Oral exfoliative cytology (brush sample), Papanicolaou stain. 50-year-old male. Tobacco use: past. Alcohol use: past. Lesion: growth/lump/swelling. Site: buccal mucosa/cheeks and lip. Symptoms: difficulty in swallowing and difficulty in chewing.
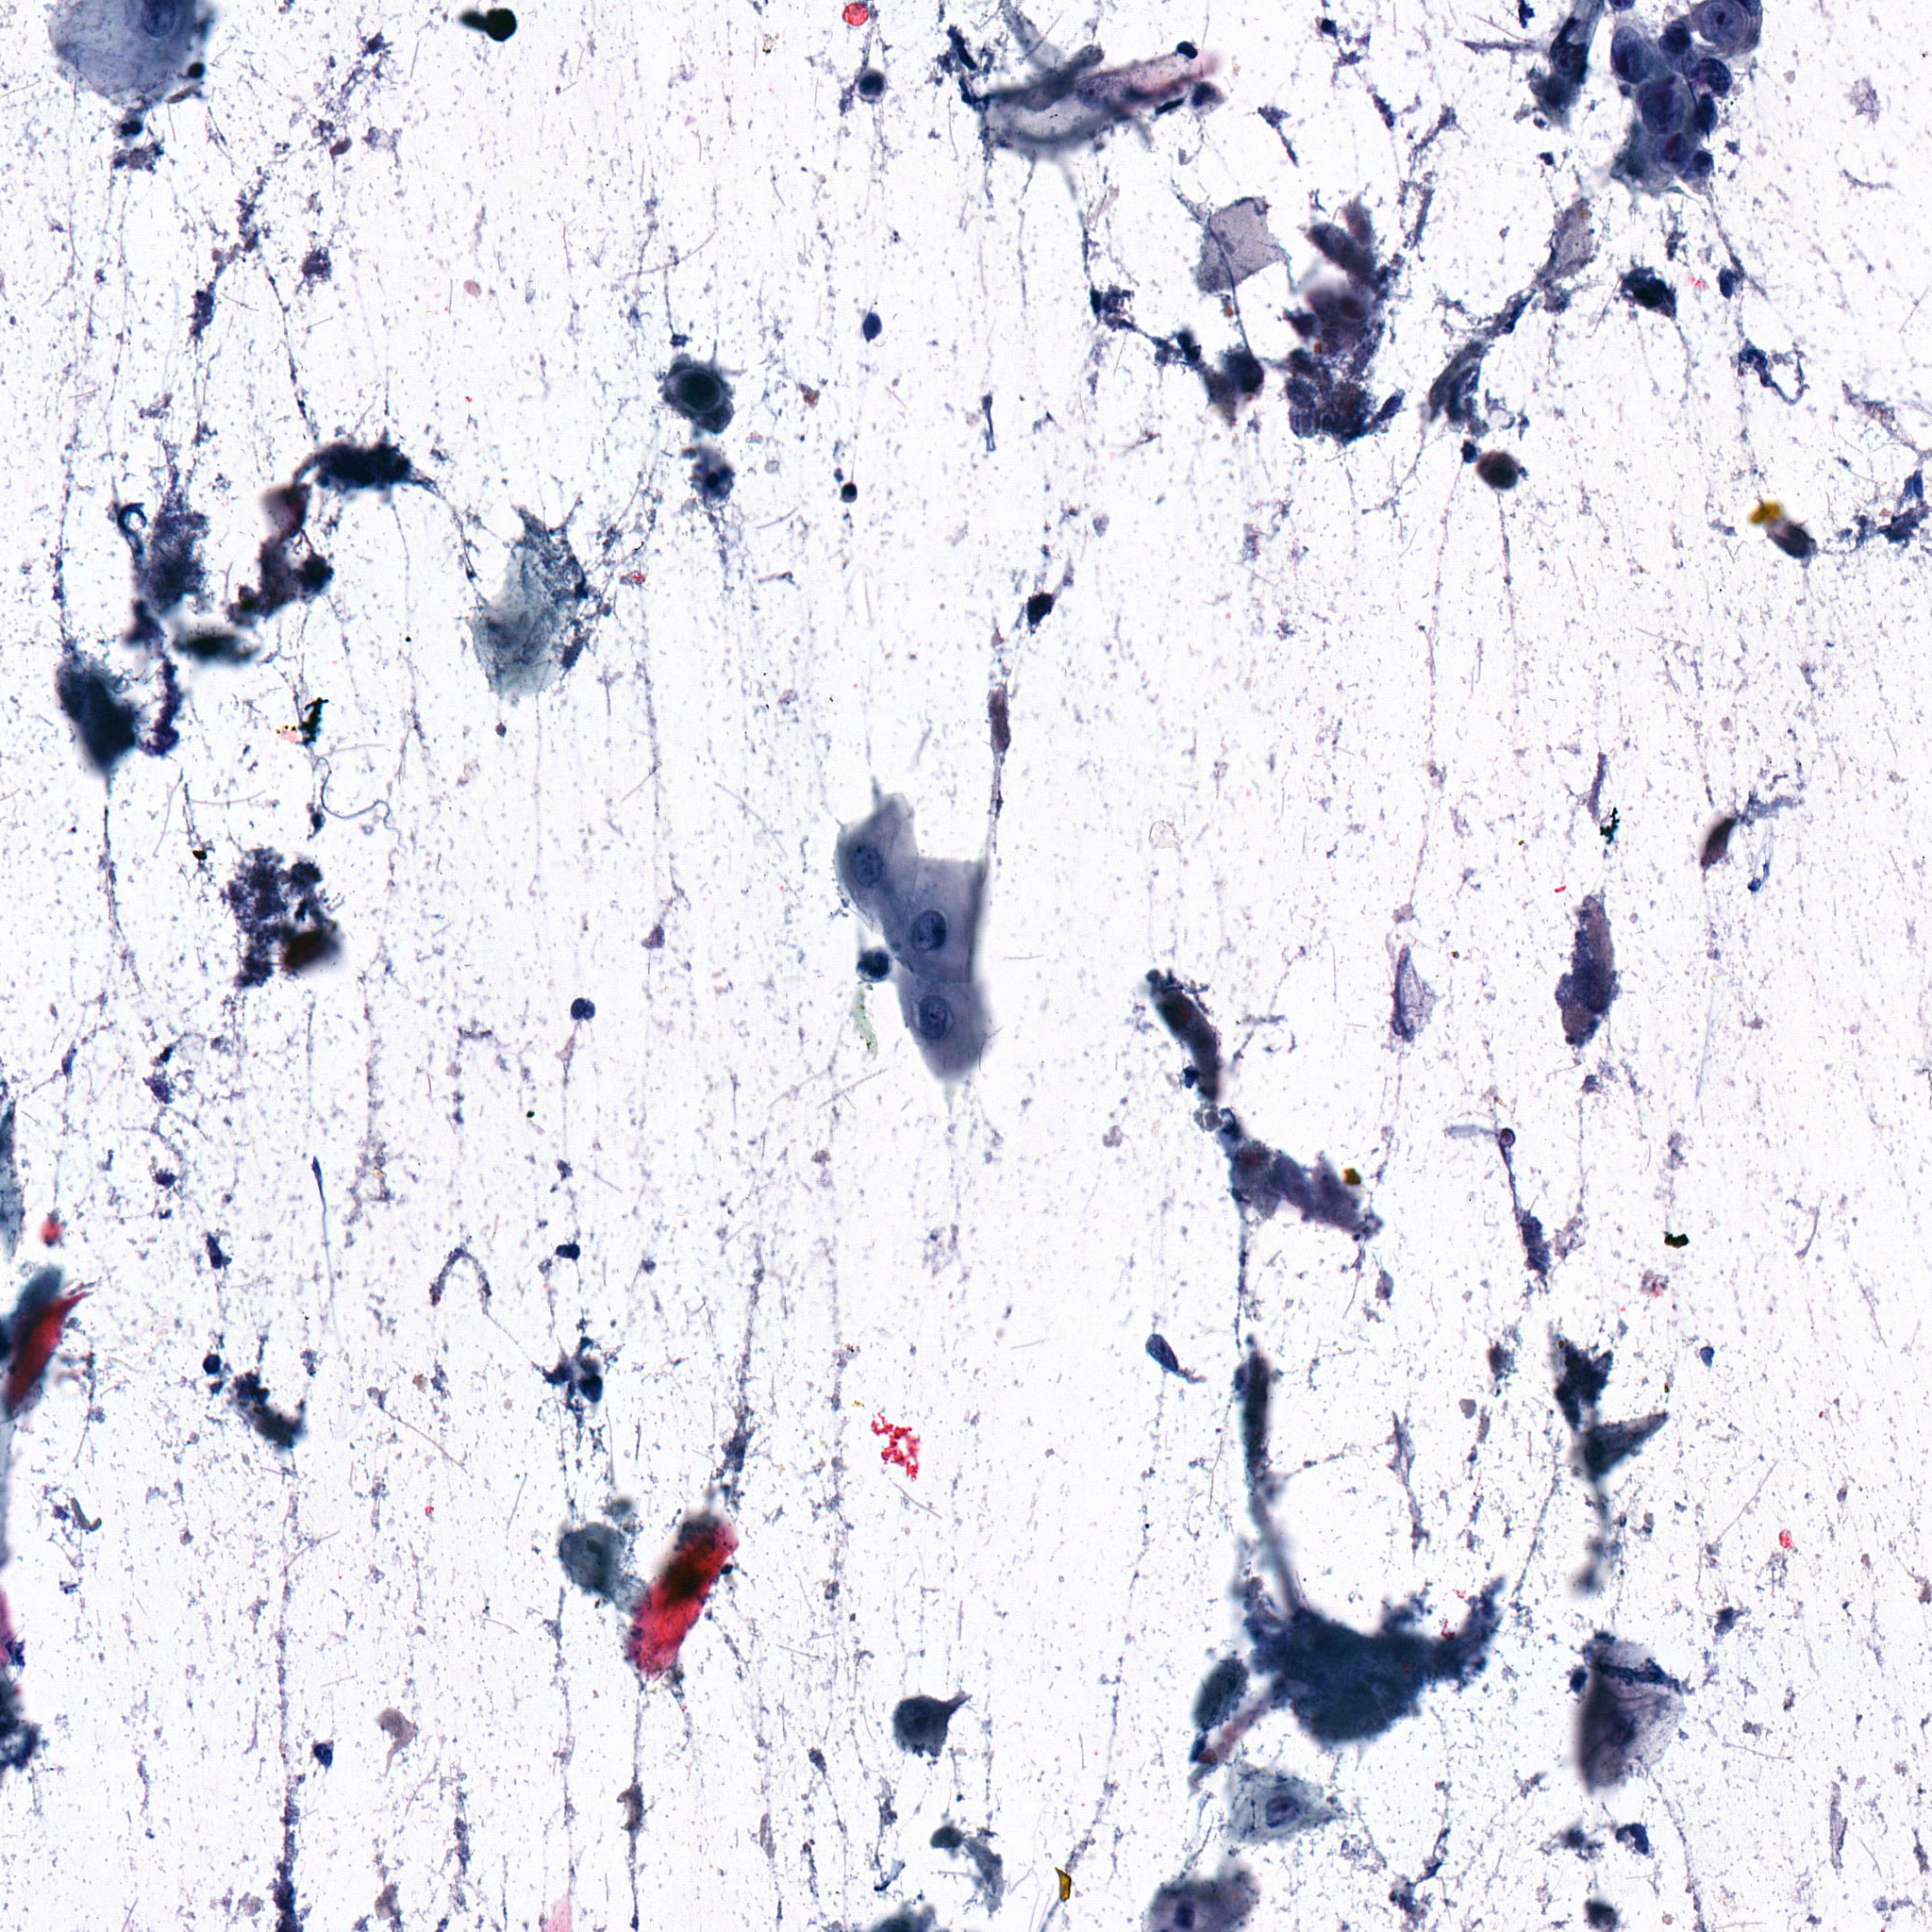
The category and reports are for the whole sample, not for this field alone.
Sample category IV (scale I to IV): malignant cells.
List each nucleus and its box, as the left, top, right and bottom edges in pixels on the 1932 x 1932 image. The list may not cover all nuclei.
Nuclei: left=143, top=0, right=175, bottom=37; left=1697, top=0, right=1750, bottom=42; left=1613, top=27, right=1650, bottom=81; left=1552, top=41, right=1576, bottom=74; left=1642, top=92, right=1685, bottom=133; left=853, top=849, right=880, bottom=886; left=912, top=912, right=941, bottom=950; left=922, top=998, right=951, bottom=1036; left=1266, top=1798, right=1298, bottom=1825
First report, for the patient: Squamous cell carcinoma.
Second report, for this slide: Many malignant cells clusters but obscured; SCC.